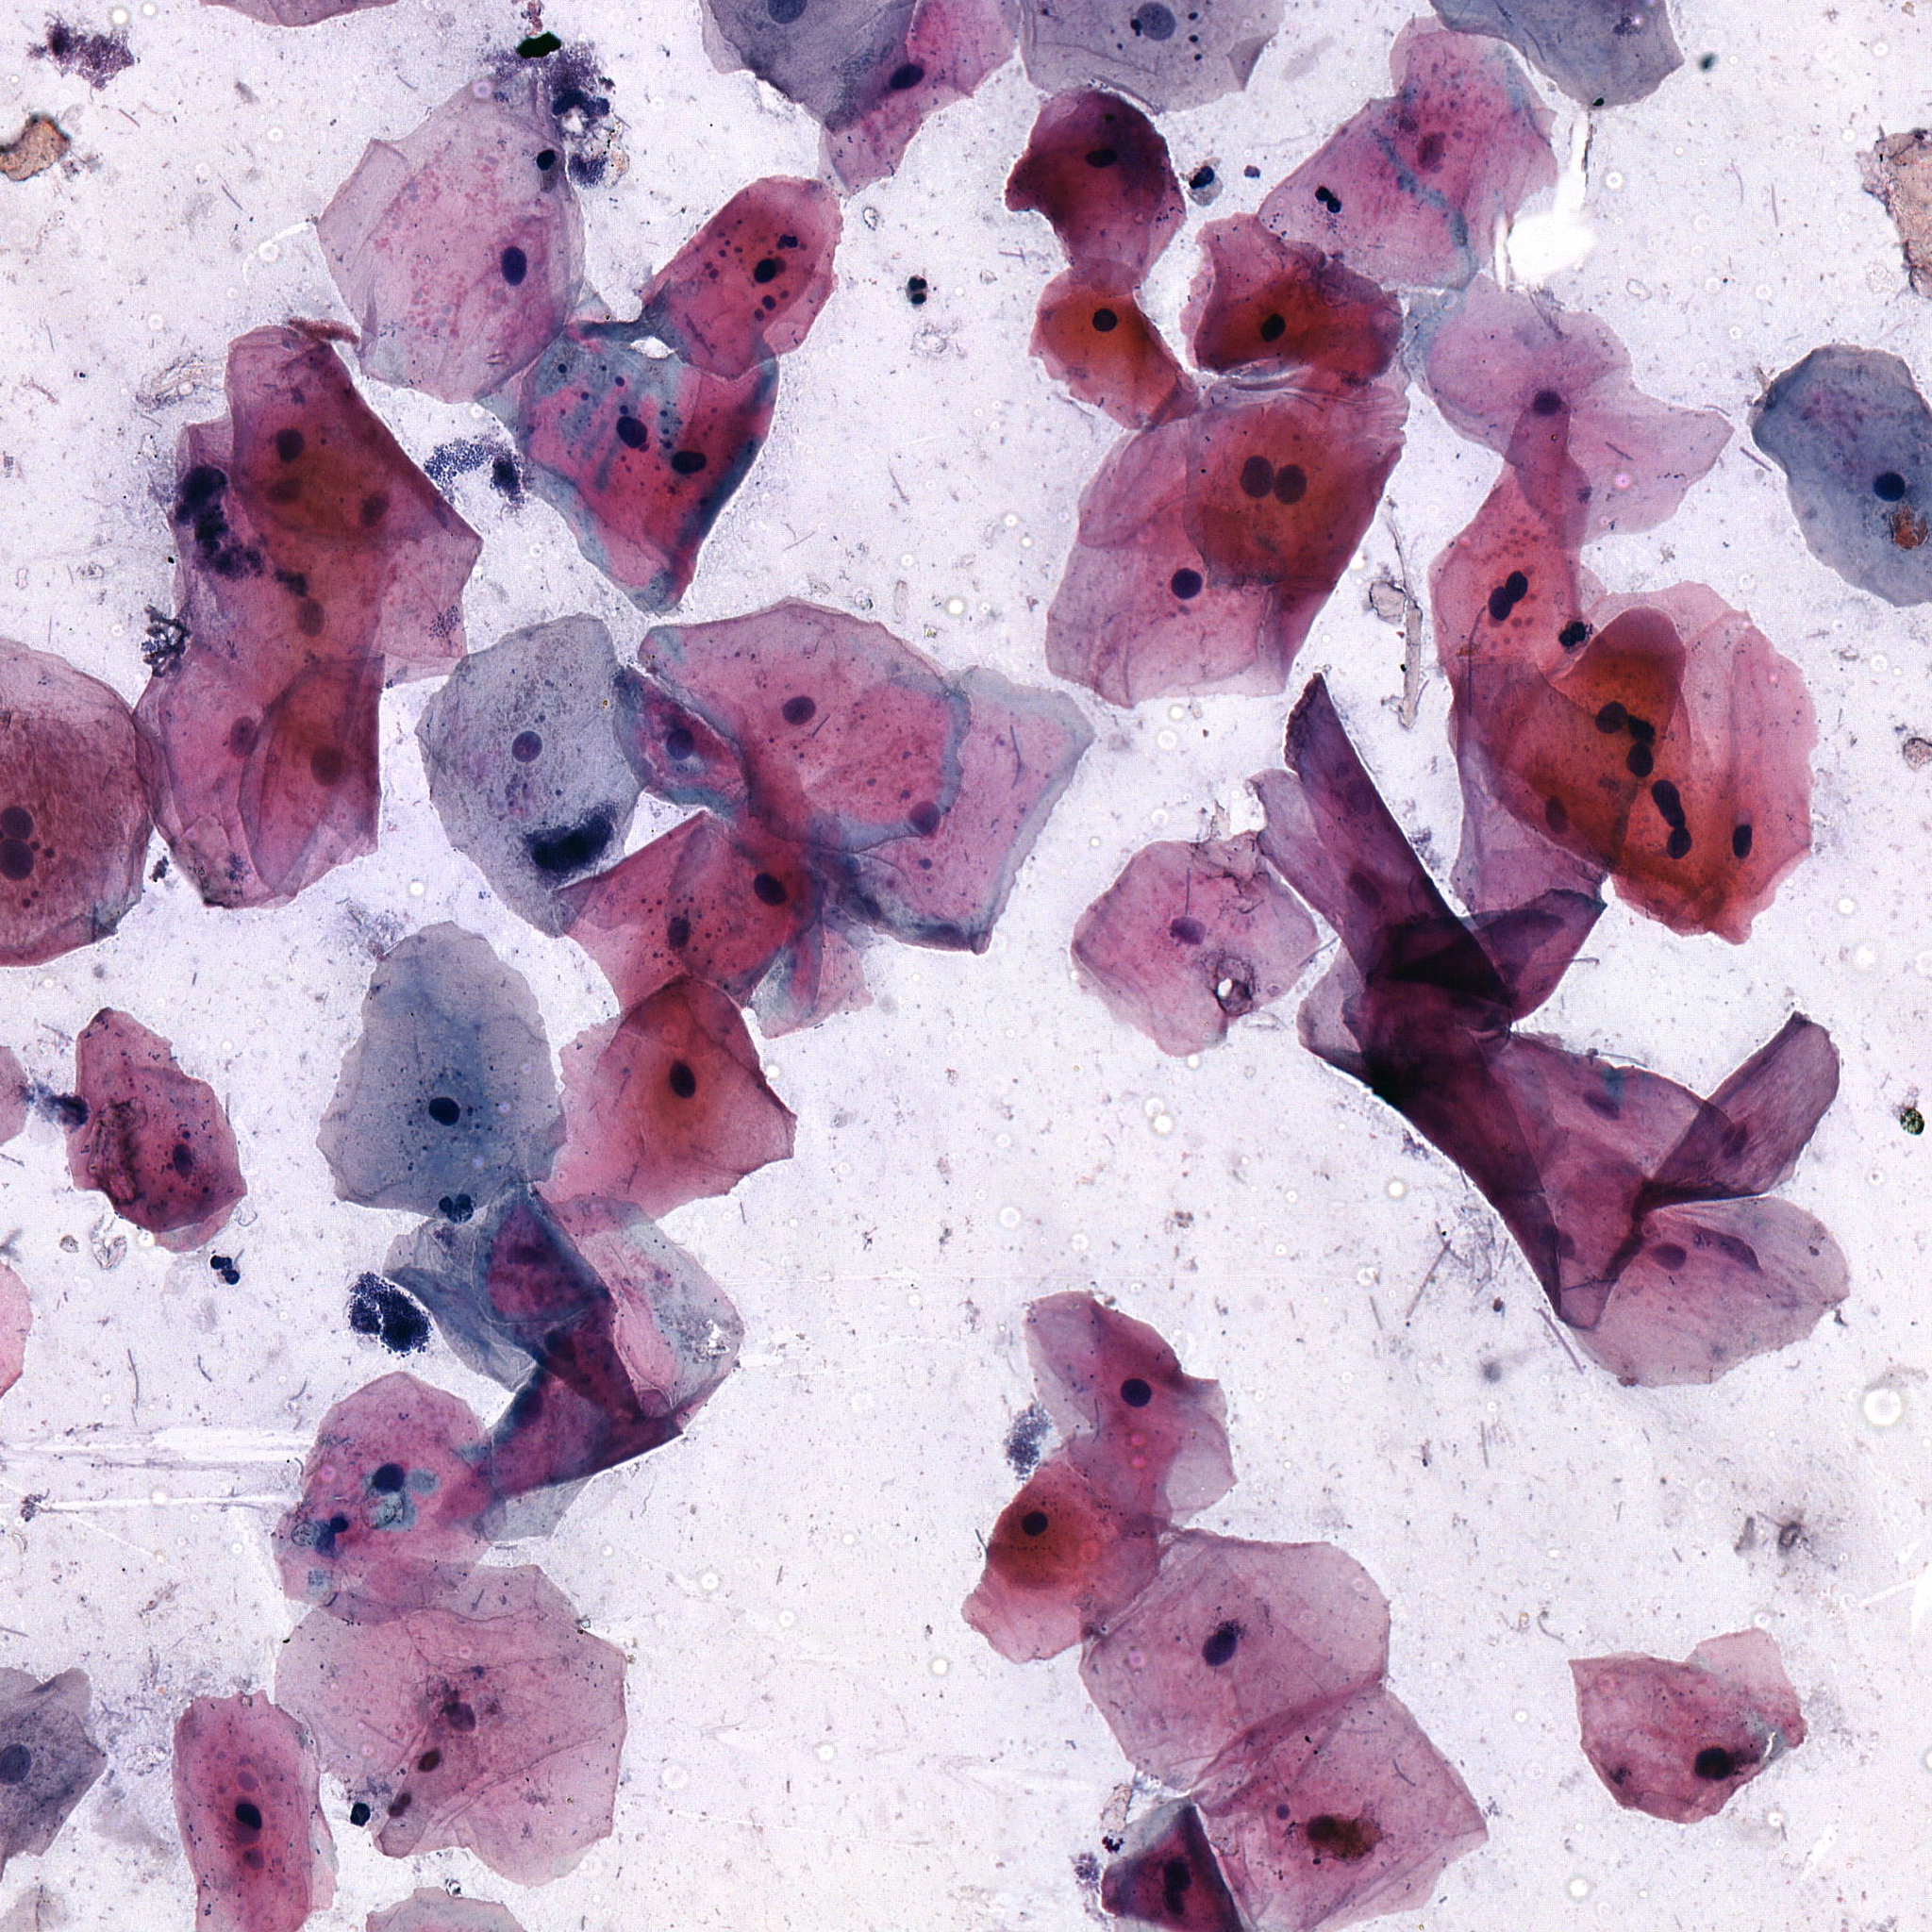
Cells brushed from the oral mucosa, Papanicolaou stain.
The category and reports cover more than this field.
The sample was graded category I on a scale from I to IV: normal or benign squamous epithelial cells, no cytological atypia.
First report, for the patient: Normal.
Second report, for this slide: NILM.
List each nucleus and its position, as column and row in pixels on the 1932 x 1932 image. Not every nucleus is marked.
Nuclei: column 787, row 12; column 1156, row 21; column 908, row 77; column 1432, row 150; column 1101, row 158; column 515, row 266; column 771, row 271; column 1104, row 320; column 1274, row 328; column 1547, row 404; column 632, row 433; column 291, row 447; column 689, row 464; column 1258, row 477; column 1291, row 485; column 1889, row 486; column 282, row 492; column 374, row 509; column 1187, row 584; column 1501, row 603; column 310, row 618; column 799, row 710; column 243, row 738; column 680, row 745; column 527, row 746; column 327, row 766; column 1361, row 797; column 1557, row 816; column 925, row 820; column 17, row 823; column 17, row 861; column 770, row 889; column 1364, row 890; column 1188, row 932; column 680, row 934; column 683, row 1079; column 1602, row 1105; column 444, row 1111; column 1733, row 1141; column 183, row 1160; column 1558, row 1241; column 527, row 1256; column 1668, row 1257; column 559, row 1346; column 1136, row 1393; column 390, row 1480; column 1035, row 1523; column 1220, row 1649; column 462, row 1718; column 1715, row 1764; column 17, row 1765; column 248, row 1816; column 1321, row 1828; column 1176, row 1873